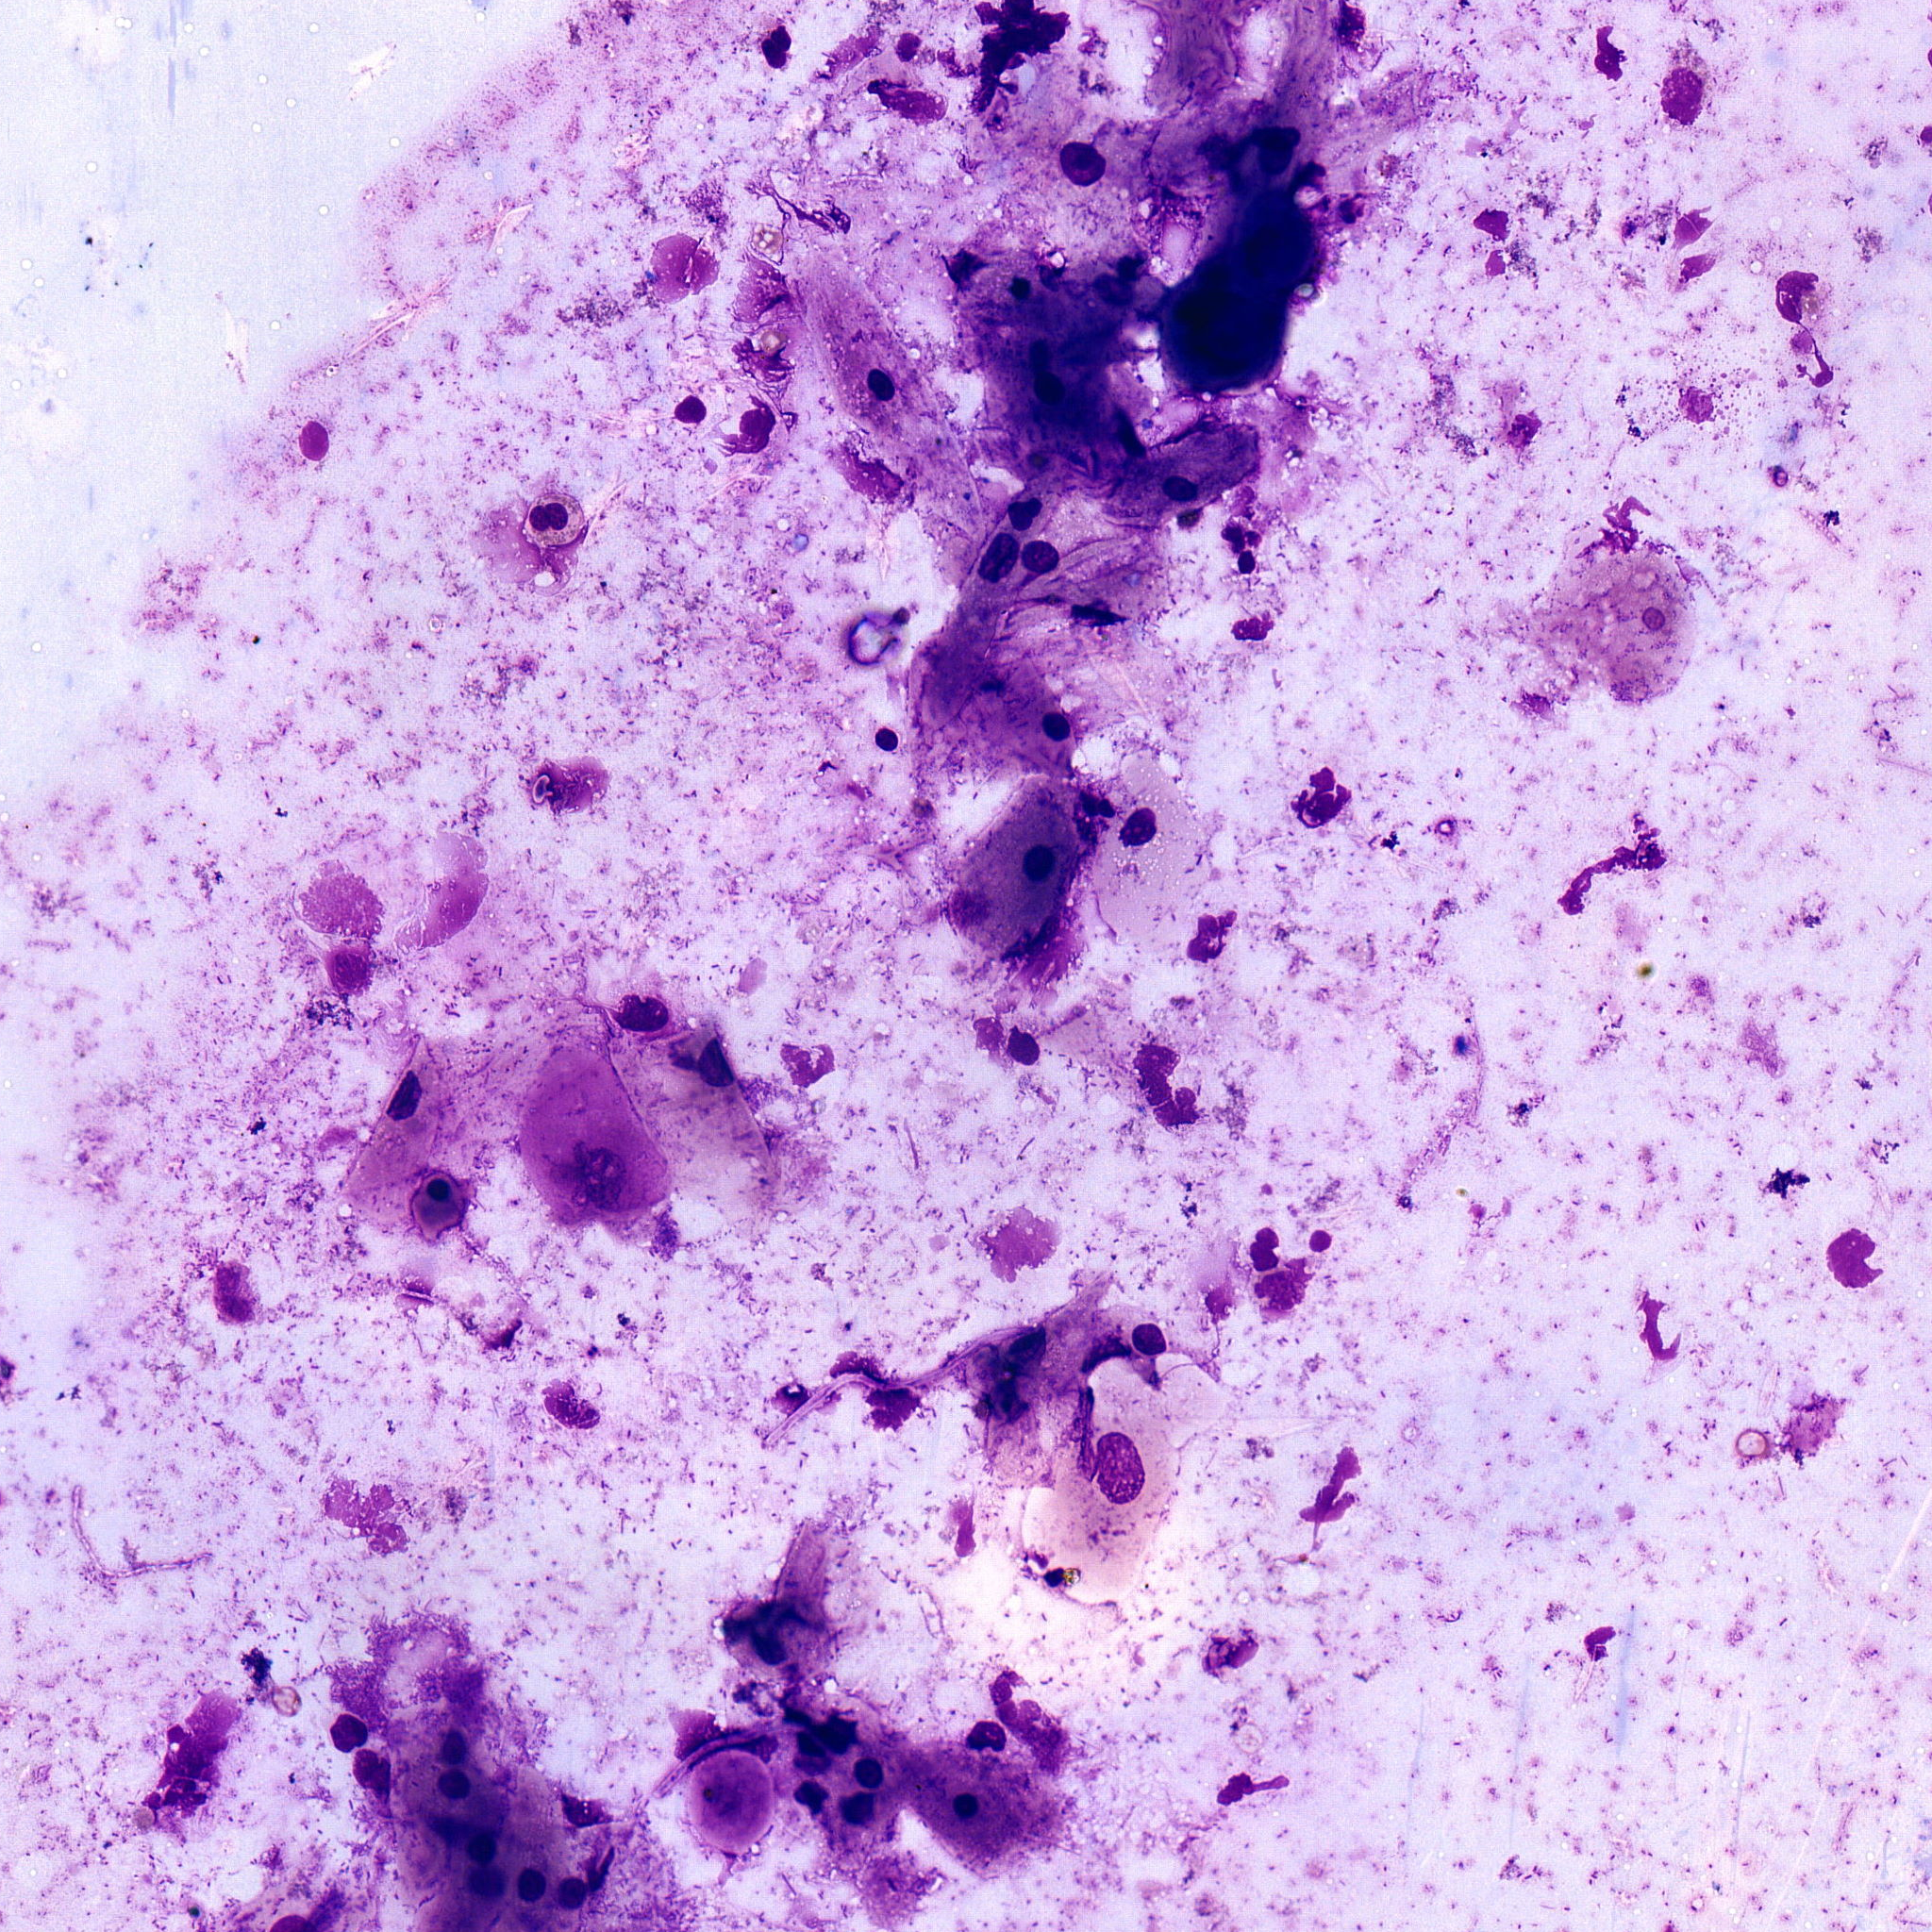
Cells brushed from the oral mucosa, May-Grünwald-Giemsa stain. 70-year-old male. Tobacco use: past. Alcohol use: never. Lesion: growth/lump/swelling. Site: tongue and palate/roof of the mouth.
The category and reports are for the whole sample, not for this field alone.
Cytological category of the sample: IV of IV, malignant cells.
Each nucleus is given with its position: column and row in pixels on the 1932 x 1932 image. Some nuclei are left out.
Nuclei: column 1083, row 164; column 1113, row 290; column 882, row 385; column 1049, row 388; column 1180, row 488; column 1040, row 557; column 998, row 557; column 1056, row 726; column 1138, row 827; column 1038, row 863; column 638, row 1013; column 404, row 1096; column 1149, row 1339; column 1120, row 1468; column 869, row 1774; column 454, row 1784; column 966, row 1805; column 858, row 1807; column 483, row 1850; column 532, row 1885; column 572, row 1893
Original report on the patient: Squamous cell carcinoma.
Later read of this slide: Enlarged nucleus, nuclear pleomorphism, N/C ratio, crumpled chromatin; SCC.